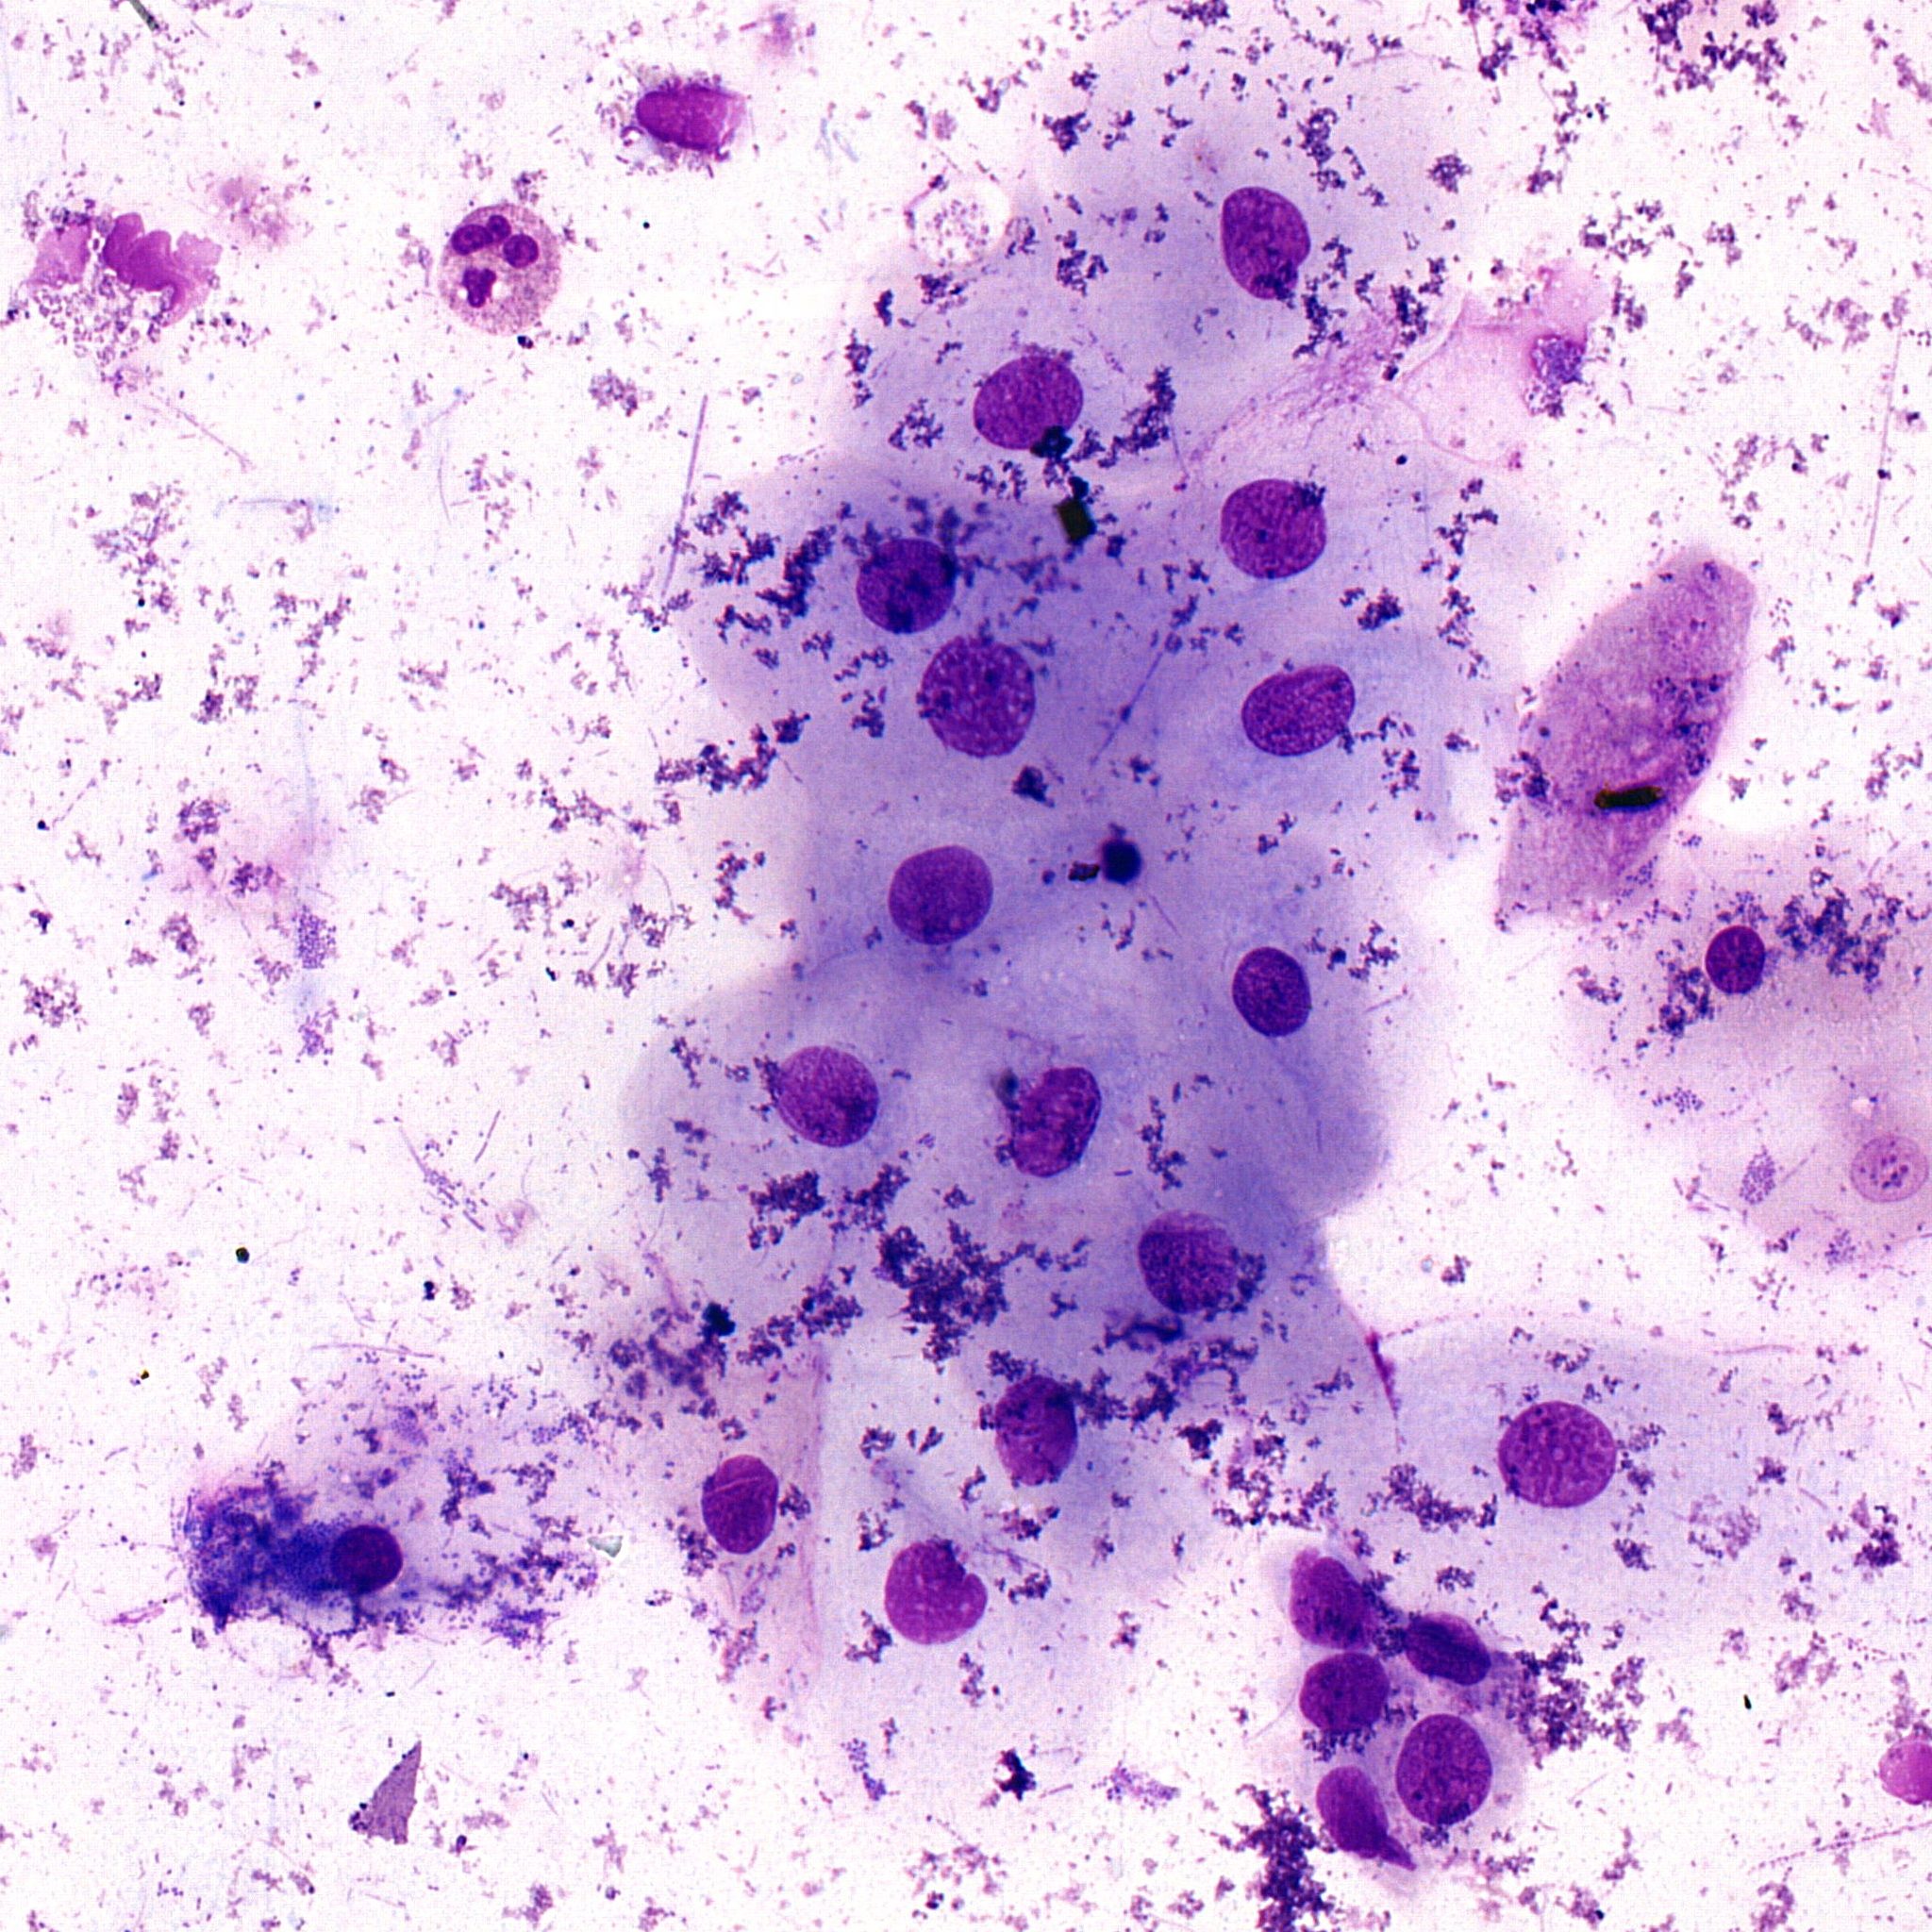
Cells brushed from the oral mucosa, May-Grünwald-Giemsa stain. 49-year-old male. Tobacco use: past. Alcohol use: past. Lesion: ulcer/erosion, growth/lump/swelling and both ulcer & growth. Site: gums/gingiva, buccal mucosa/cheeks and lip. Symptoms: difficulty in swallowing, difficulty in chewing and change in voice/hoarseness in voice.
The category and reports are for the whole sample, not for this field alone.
The sample was graded category I on a scale from I to IV: benign squamous cells without atypia.
Patient's initial cytology report: Normal.
Review of this slide: Normal.
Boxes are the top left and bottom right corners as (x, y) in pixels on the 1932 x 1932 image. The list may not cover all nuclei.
Nuclei: (1222, 188), (1309, 299); (973, 345), (1082, 448); (1220, 479), (1325, 578); (856, 539), (958, 632); (916, 637), (1035, 757); (1241, 664), (1355, 756); (888, 846), (992, 943); (1704, 928), (1768, 996); (1232, 947), (1310, 1037); (758, 1046), (878, 1146); (1013, 1070), (1098, 1172); (1852, 1133), (1932, 1203); (1137, 1210), (1242, 1311); (999, 1380), (1077, 1482); (1496, 1400), (1616, 1506); (701, 1455), (777, 1553); (333, 1526), (402, 1592); (884, 1538), (987, 1643); (1395, 1714), (1491, 1826)